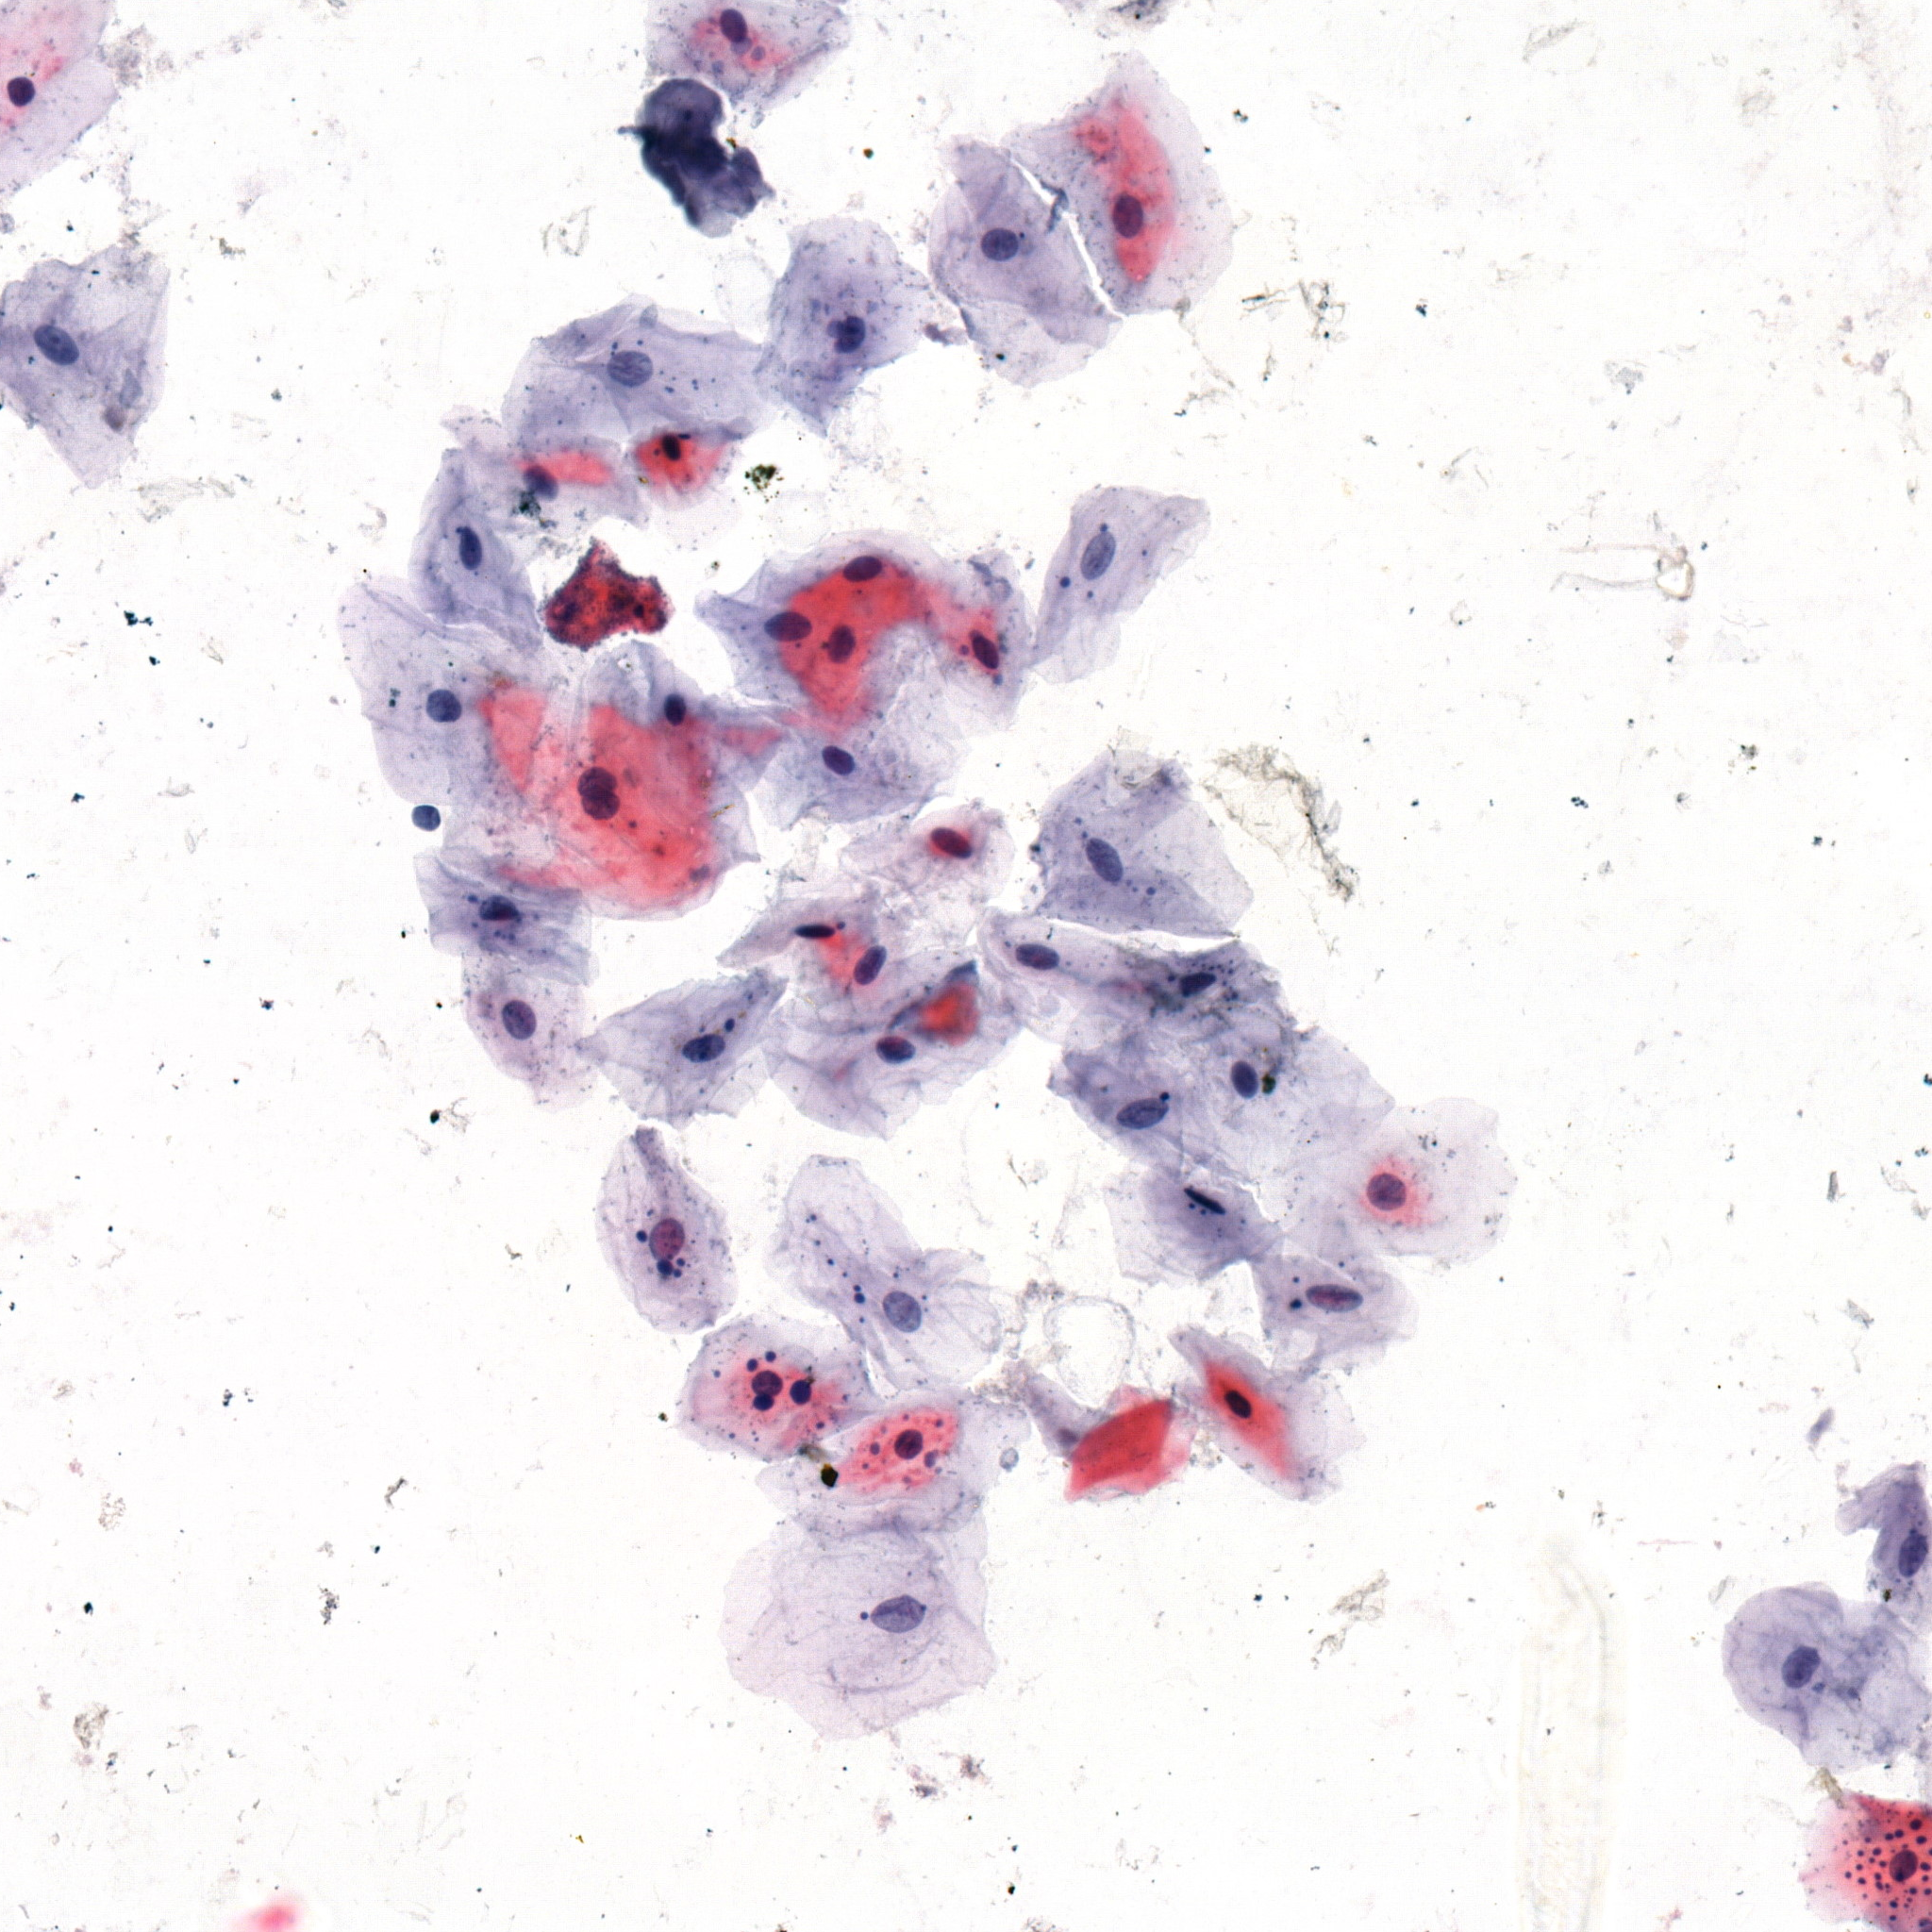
Cells brushed from the oral mucosa, Papanicolaou stain.
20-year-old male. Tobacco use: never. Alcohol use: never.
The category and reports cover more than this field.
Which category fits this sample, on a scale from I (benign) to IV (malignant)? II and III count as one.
Category I: benign squamous cells without atypia.
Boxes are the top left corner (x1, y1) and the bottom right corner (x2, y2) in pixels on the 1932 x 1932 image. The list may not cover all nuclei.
Nuclei: x1=717, y1=8, x2=748, y2=46; x1=6, y1=75, x2=36, y2=108; x1=1111, y1=193, x2=1145, y2=238; x1=979, y1=227, x2=1024, y2=261; x1=831, y1=318, x2=866, y2=354; x1=33, y1=324, x2=79, y2=365; x1=607, y1=348, x2=652, y2=387; x1=658, y1=433, x2=683, y2=461; x1=524, y1=467, x2=558, y2=501; x1=455, y1=525, x2=483, y2=571; x1=1080, y1=531, x2=1115, y2=579; x1=840, y1=555, x2=884, y2=583; x1=765, y1=610, x2=811, y2=642; x1=826, y1=625, x2=857, y2=662; x1=964, y1=629, x2=1001, y2=673; x1=425, y1=689, x2=461, y2=723; x1=662, y1=692, x2=688, y2=725; x1=821, y1=745, x2=856, y2=775; x1=577, y1=767, x2=620, y2=820; x1=926, y1=824, x2=975, y2=858; x1=1083, y1=836, x2=1123, y2=884; x1=478, y1=896, x2=519, y2=920; x1=1014, y1=942, x2=1059, y2=971; x1=852, y1=945, x2=887, y2=985; x1=1179, y1=973, x2=1217, y2=996; x1=500, y1=998, x2=537, y2=1040; x1=680, y1=1032, x2=726, y2=1063; x1=874, y1=1033, x2=915, y2=1064; x1=1229, y1=1060, x2=1261, y2=1098; x1=1115, y1=1095, x2=1169, y2=1130; x1=1367, y1=1174, x2=1406, y2=1211; x1=650, y1=1218, x2=684, y2=1262; x1=1306, y1=1285, x2=1361, y2=1313; x1=881, y1=1290, x2=923, y2=1333; x1=752, y1=1371, x2=782, y2=1395; x1=1223, y1=1389, x2=1252, y2=1420; x1=892, y1=1428, x2=924, y2=1459; x1=1897, y1=1528, x2=1931, y2=1576; x1=872, y1=1595, x2=925, y2=1632; x1=1782, y1=1645, x2=1821, y2=1688; x1=1890, y1=1850, x2=1919, y2=1883
Original report on the patient: Superficial squamous epithelial cells in an amorphous background.
Later read of this slide: Superficial cells in amorphous background, NILM.